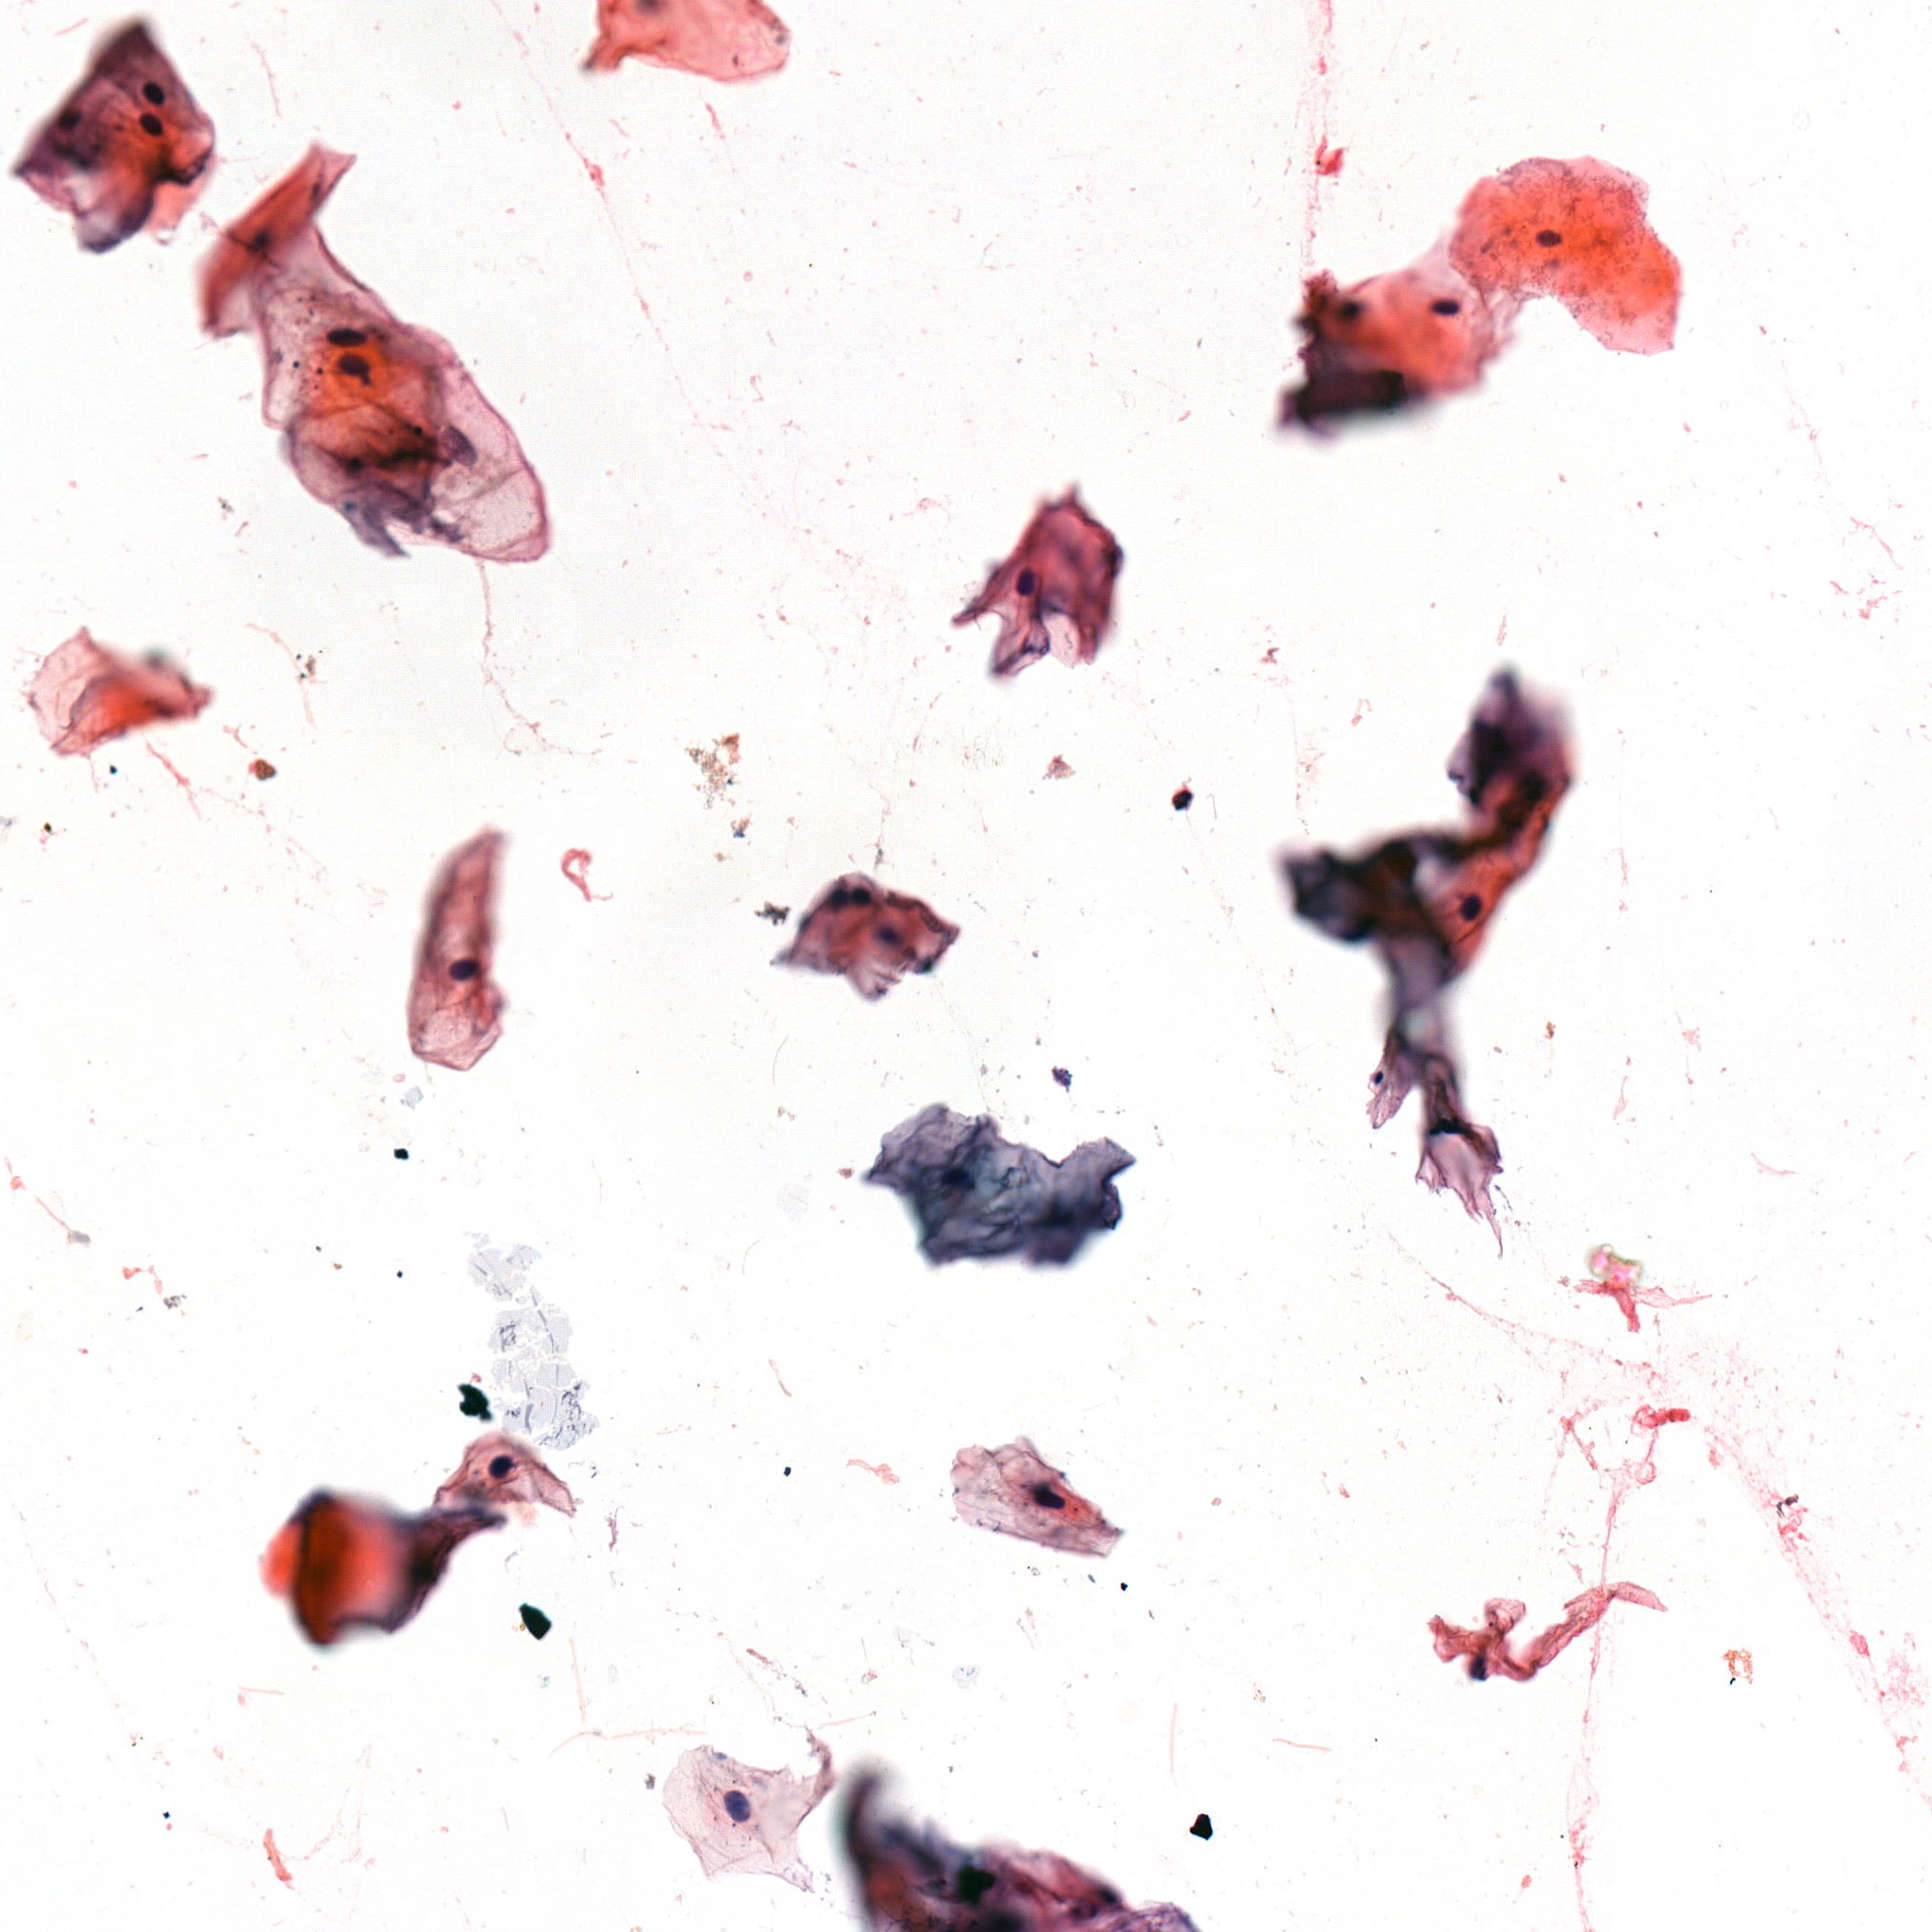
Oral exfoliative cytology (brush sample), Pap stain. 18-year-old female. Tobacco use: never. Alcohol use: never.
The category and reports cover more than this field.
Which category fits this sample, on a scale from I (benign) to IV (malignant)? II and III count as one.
Category I: benign squamous cells without atypia.
First report, for the patient: Normal.
Second report, for this slide: NILM.
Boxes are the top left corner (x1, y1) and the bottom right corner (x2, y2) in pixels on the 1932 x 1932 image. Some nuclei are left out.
Nuclei: x1=142, y1=81, x2=164, y2=105; x1=139, y1=112, x2=162, y2=135; x1=1536, y1=229, x2=1561, y2=246; x1=1429, y1=298, x2=1459, y2=315; x1=326, y1=327, x2=366, y2=345; x1=337, y1=354, x2=369, y2=377; x1=439, y1=425, x2=476, y2=466; x1=1015, y1=569, x2=1035, y2=595; x1=1458, y1=892, x2=1482, y2=921; x1=447, y1=957, x2=479, y2=981; x1=488, y1=1455, x2=515, y2=1478; x1=1031, y1=1482, x2=1064, y2=1508; x1=723, y1=1789, x2=751, y2=1822